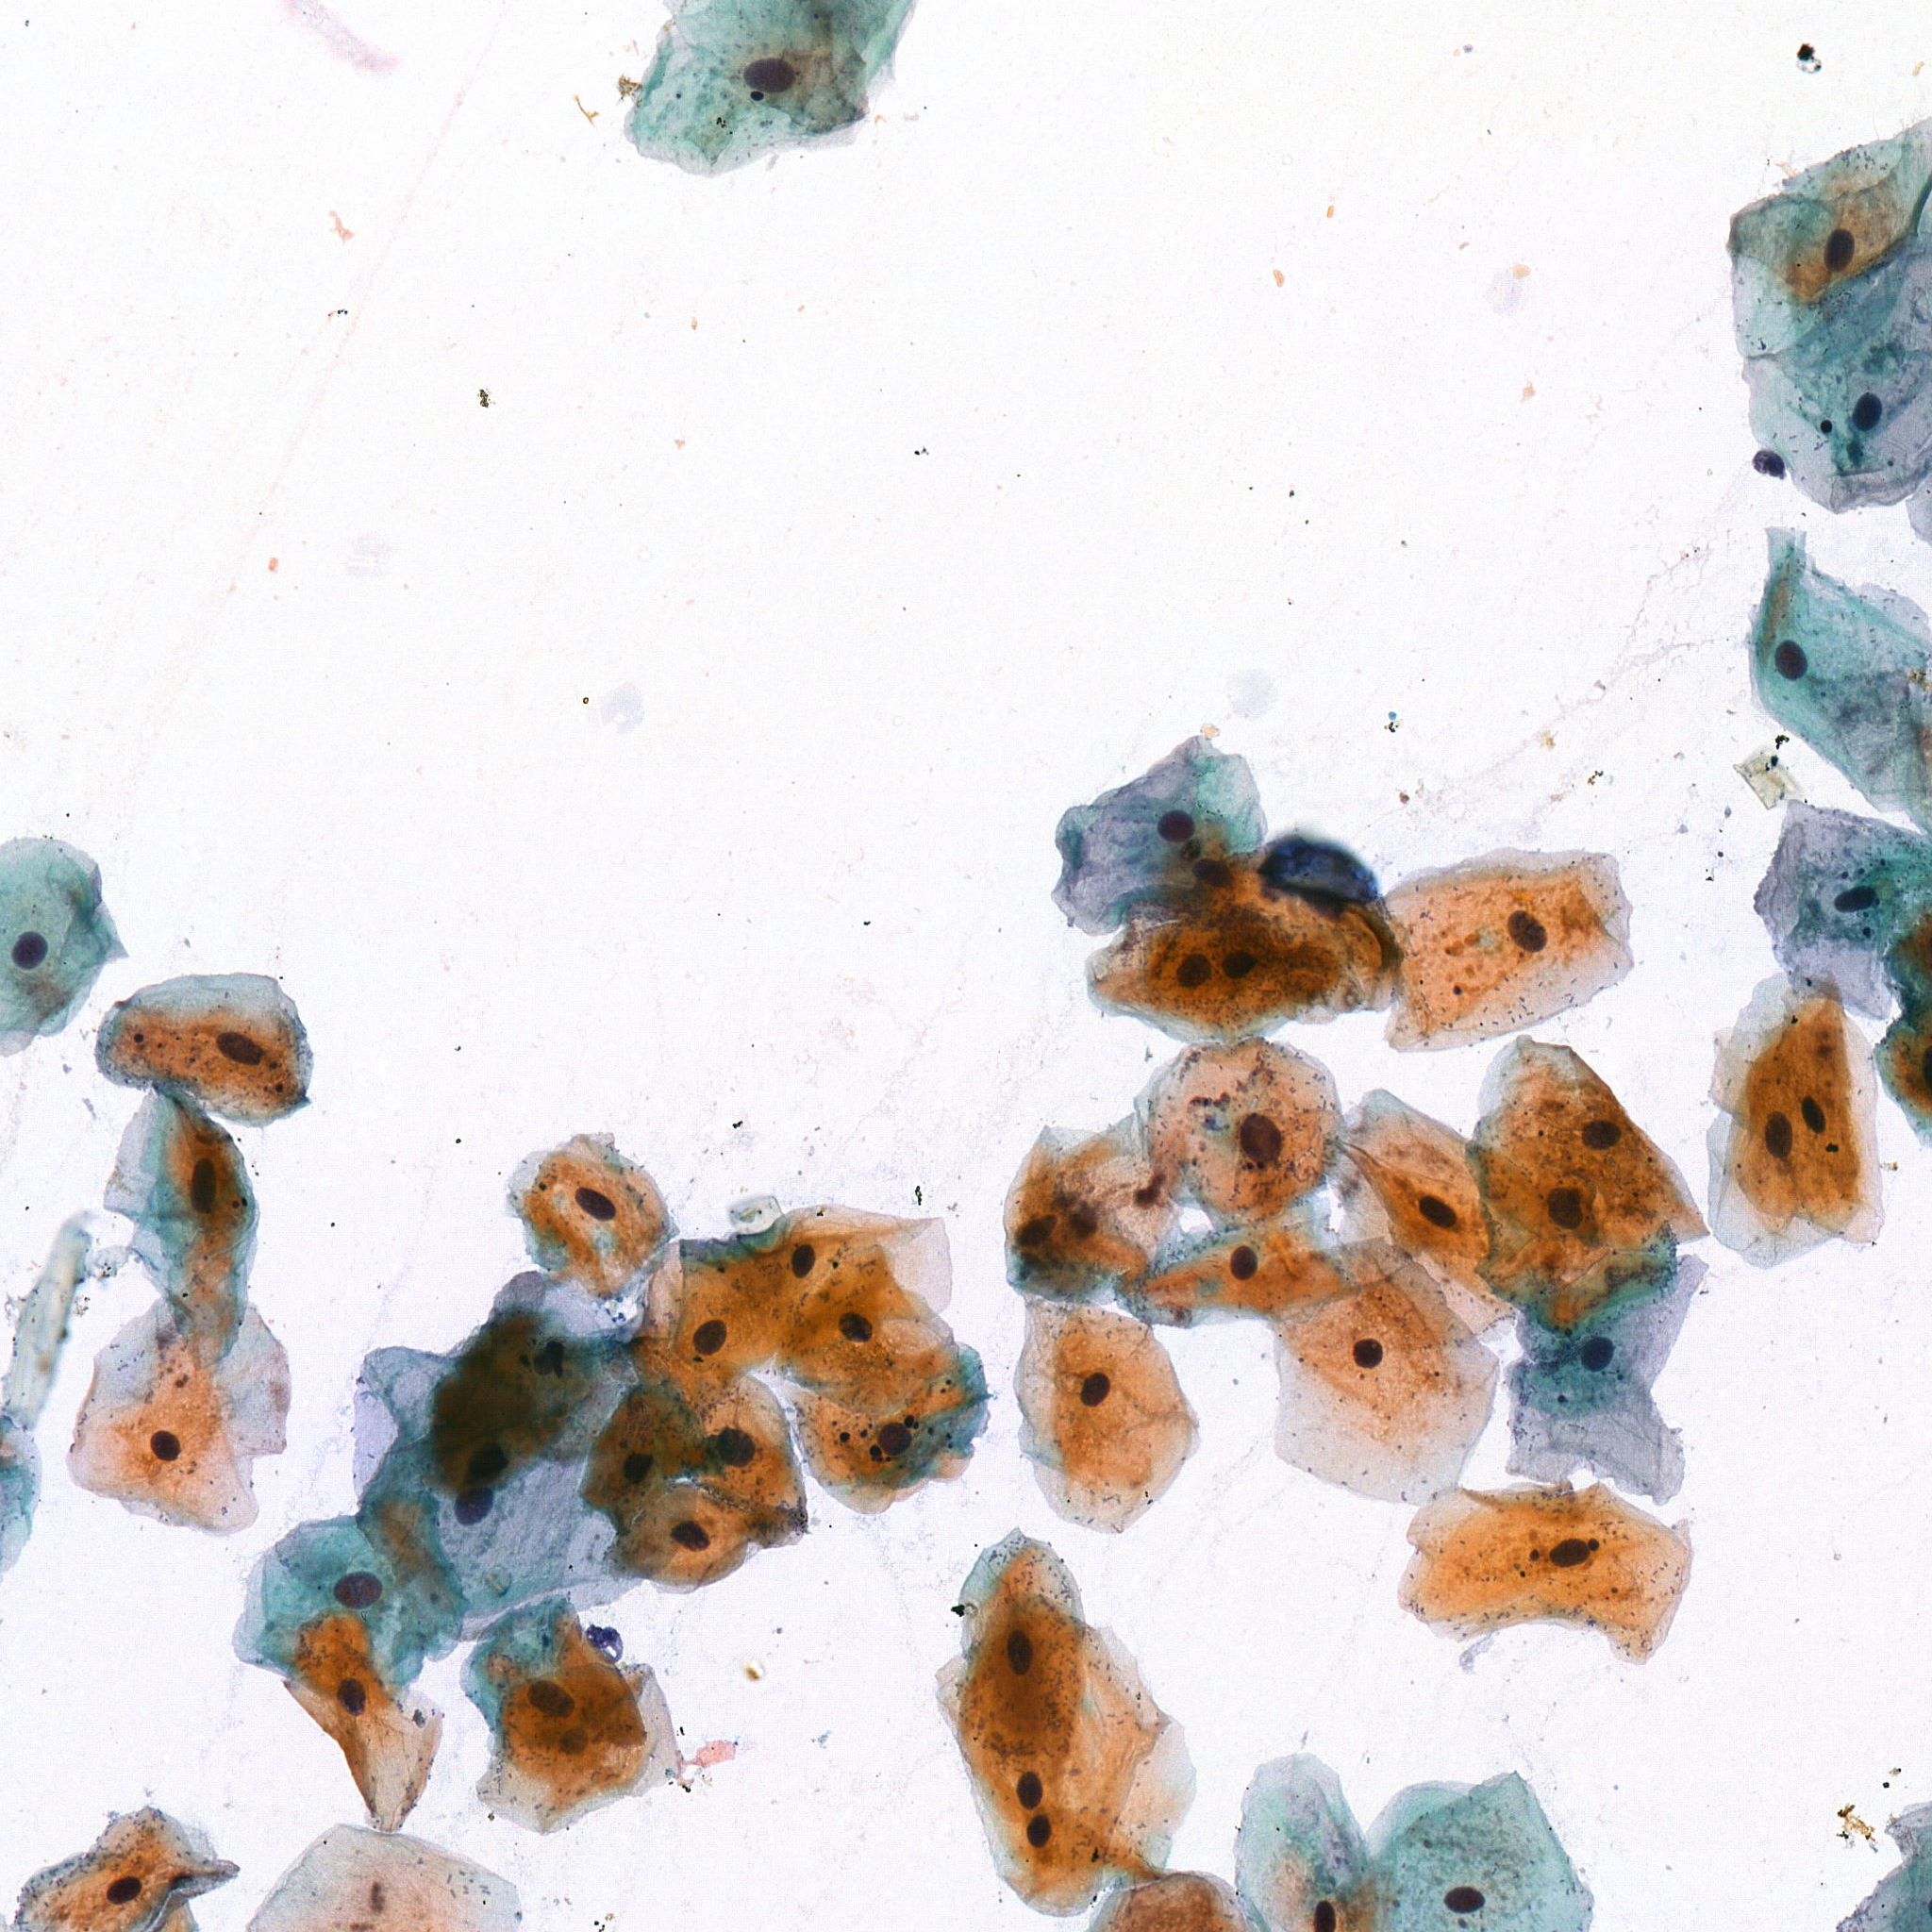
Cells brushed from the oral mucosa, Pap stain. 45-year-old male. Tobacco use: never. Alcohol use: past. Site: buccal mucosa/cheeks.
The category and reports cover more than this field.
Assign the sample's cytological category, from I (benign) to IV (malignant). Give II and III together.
Category I: benign squamous cells without atypia.
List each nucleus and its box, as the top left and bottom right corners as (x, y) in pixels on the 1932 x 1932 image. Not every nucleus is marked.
Nuclei: (744, 58), (796, 93); (1824, 228), (1854, 271); (1854, 392), (1882, 430); (1774, 639), (1807, 681); (1158, 810), (1195, 841); (1834, 885), (1879, 914); (1507, 910), (1547, 953); (10, 932), (50, 971); (1223, 951), (1257, 979); (1175, 953), (1212, 988); (215, 1030), (263, 1065); (1800, 1096), (1827, 1134); (1766, 1112), (1792, 1158); (1581, 1120), (1620, 1152); (1238, 1113), (1281, 1162); (191, 1158), (217, 1213); (574, 1187), (617, 1222); (1548, 1189), (1582, 1229); (1418, 1196), (1457, 1227); (1017, 1214), (1057, 1246); (792, 1244), (816, 1279); (1229, 1245), (1258, 1282); (839, 1311), (873, 1343); (692, 1320), (726, 1356); (1353, 1339), (1385, 1370); (1580, 1338), (1615, 1371); (1080, 1372), (1110, 1407); (876, 1421), (911, 1457); (149, 1430), (181, 1461); (717, 1428), (754, 1468); (620, 1454), (653, 1485); (453, 1487), (494, 1526); (670, 1522), (710, 1552); (1549, 1539), (1590, 1566); (333, 1572), (382, 1607); (1008, 1629), (1033, 1676); (335, 1678), (367, 1717); (526, 1680), (575, 1719); (559, 1728), (589, 1754); (1018, 1772), (1043, 1810); (1027, 1814), (1052, 1848); (105, 1875), (142, 1904); (1444, 1887), (1486, 1913); (1313, 1899), (1337, 1932)
Patient's initial cytology report: Absence of atypical or abnormal cells.
Review of this slide: NILM.